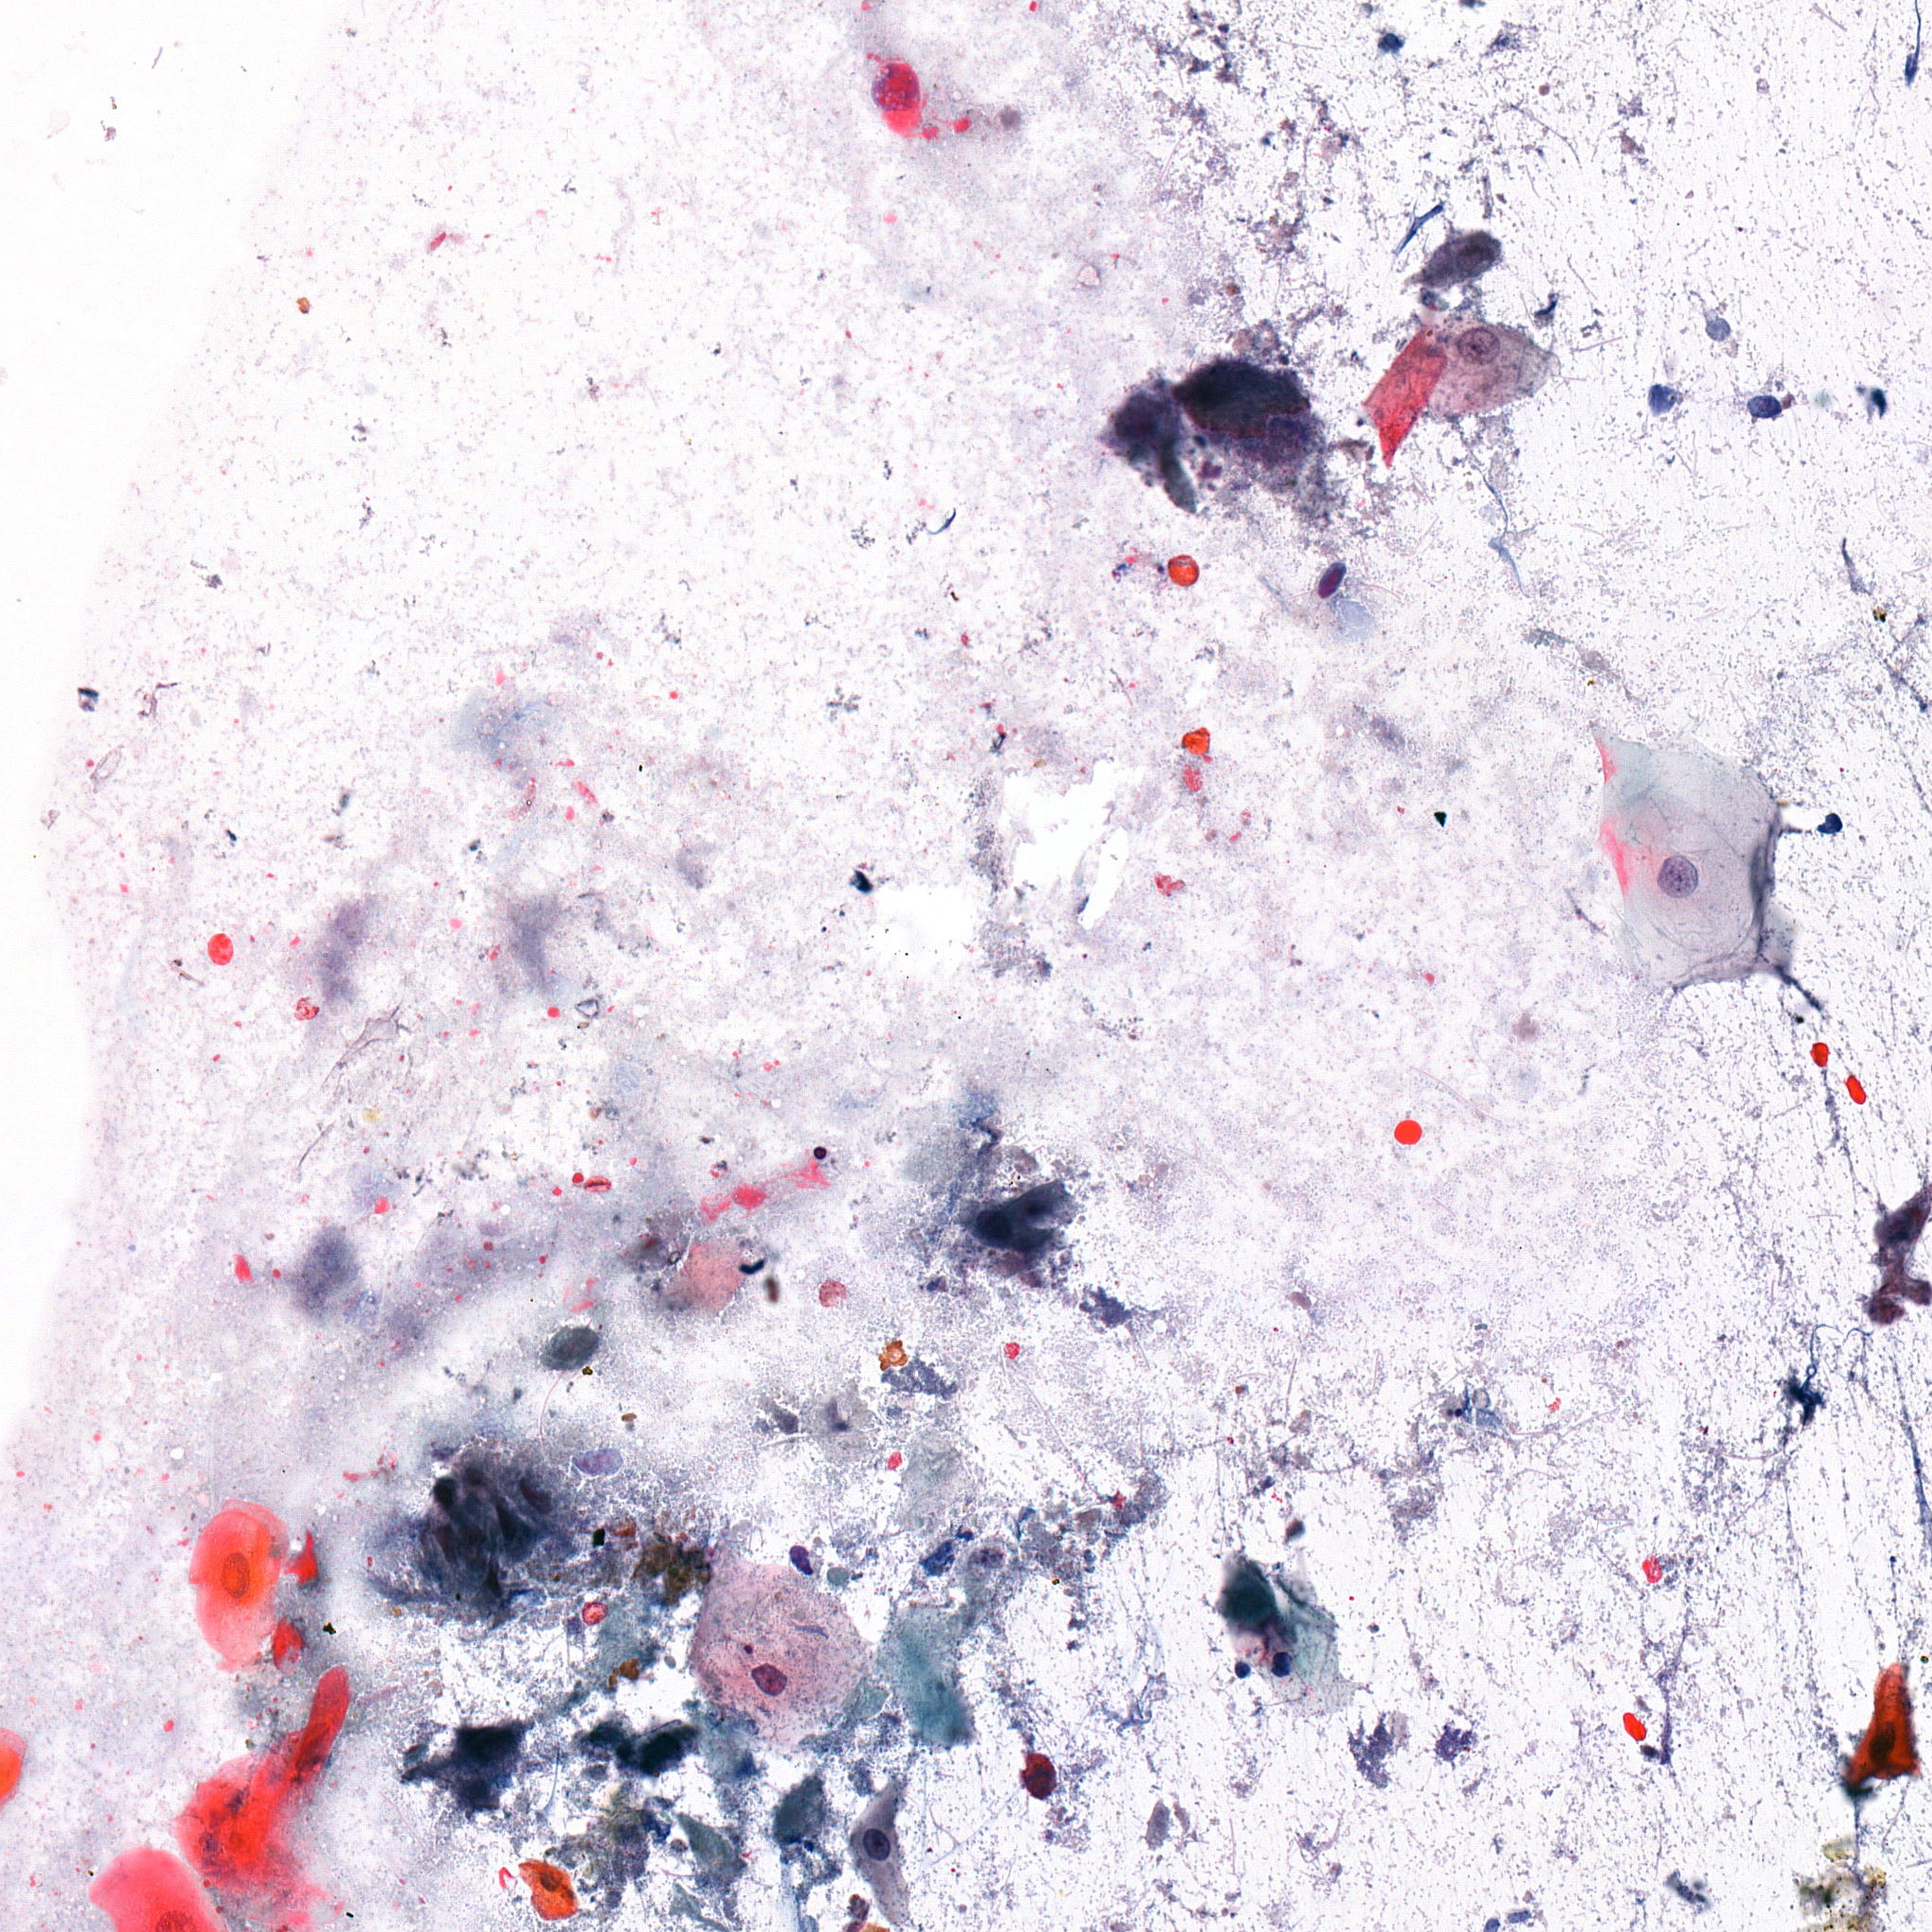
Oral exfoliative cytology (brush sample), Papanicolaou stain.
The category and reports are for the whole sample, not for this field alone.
Sample category IV (scale I to IV): malignant cells.
Original report on the patient: Squamous cell carcinoma.
Later read of this slide: Many malignant cells clusters but obscured; SCC.
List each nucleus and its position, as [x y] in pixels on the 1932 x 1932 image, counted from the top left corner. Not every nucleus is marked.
Nuclei: [1478 346]; [1678 876]; [236 1575]; [768 1680]; [876 1844]; [180 1922]